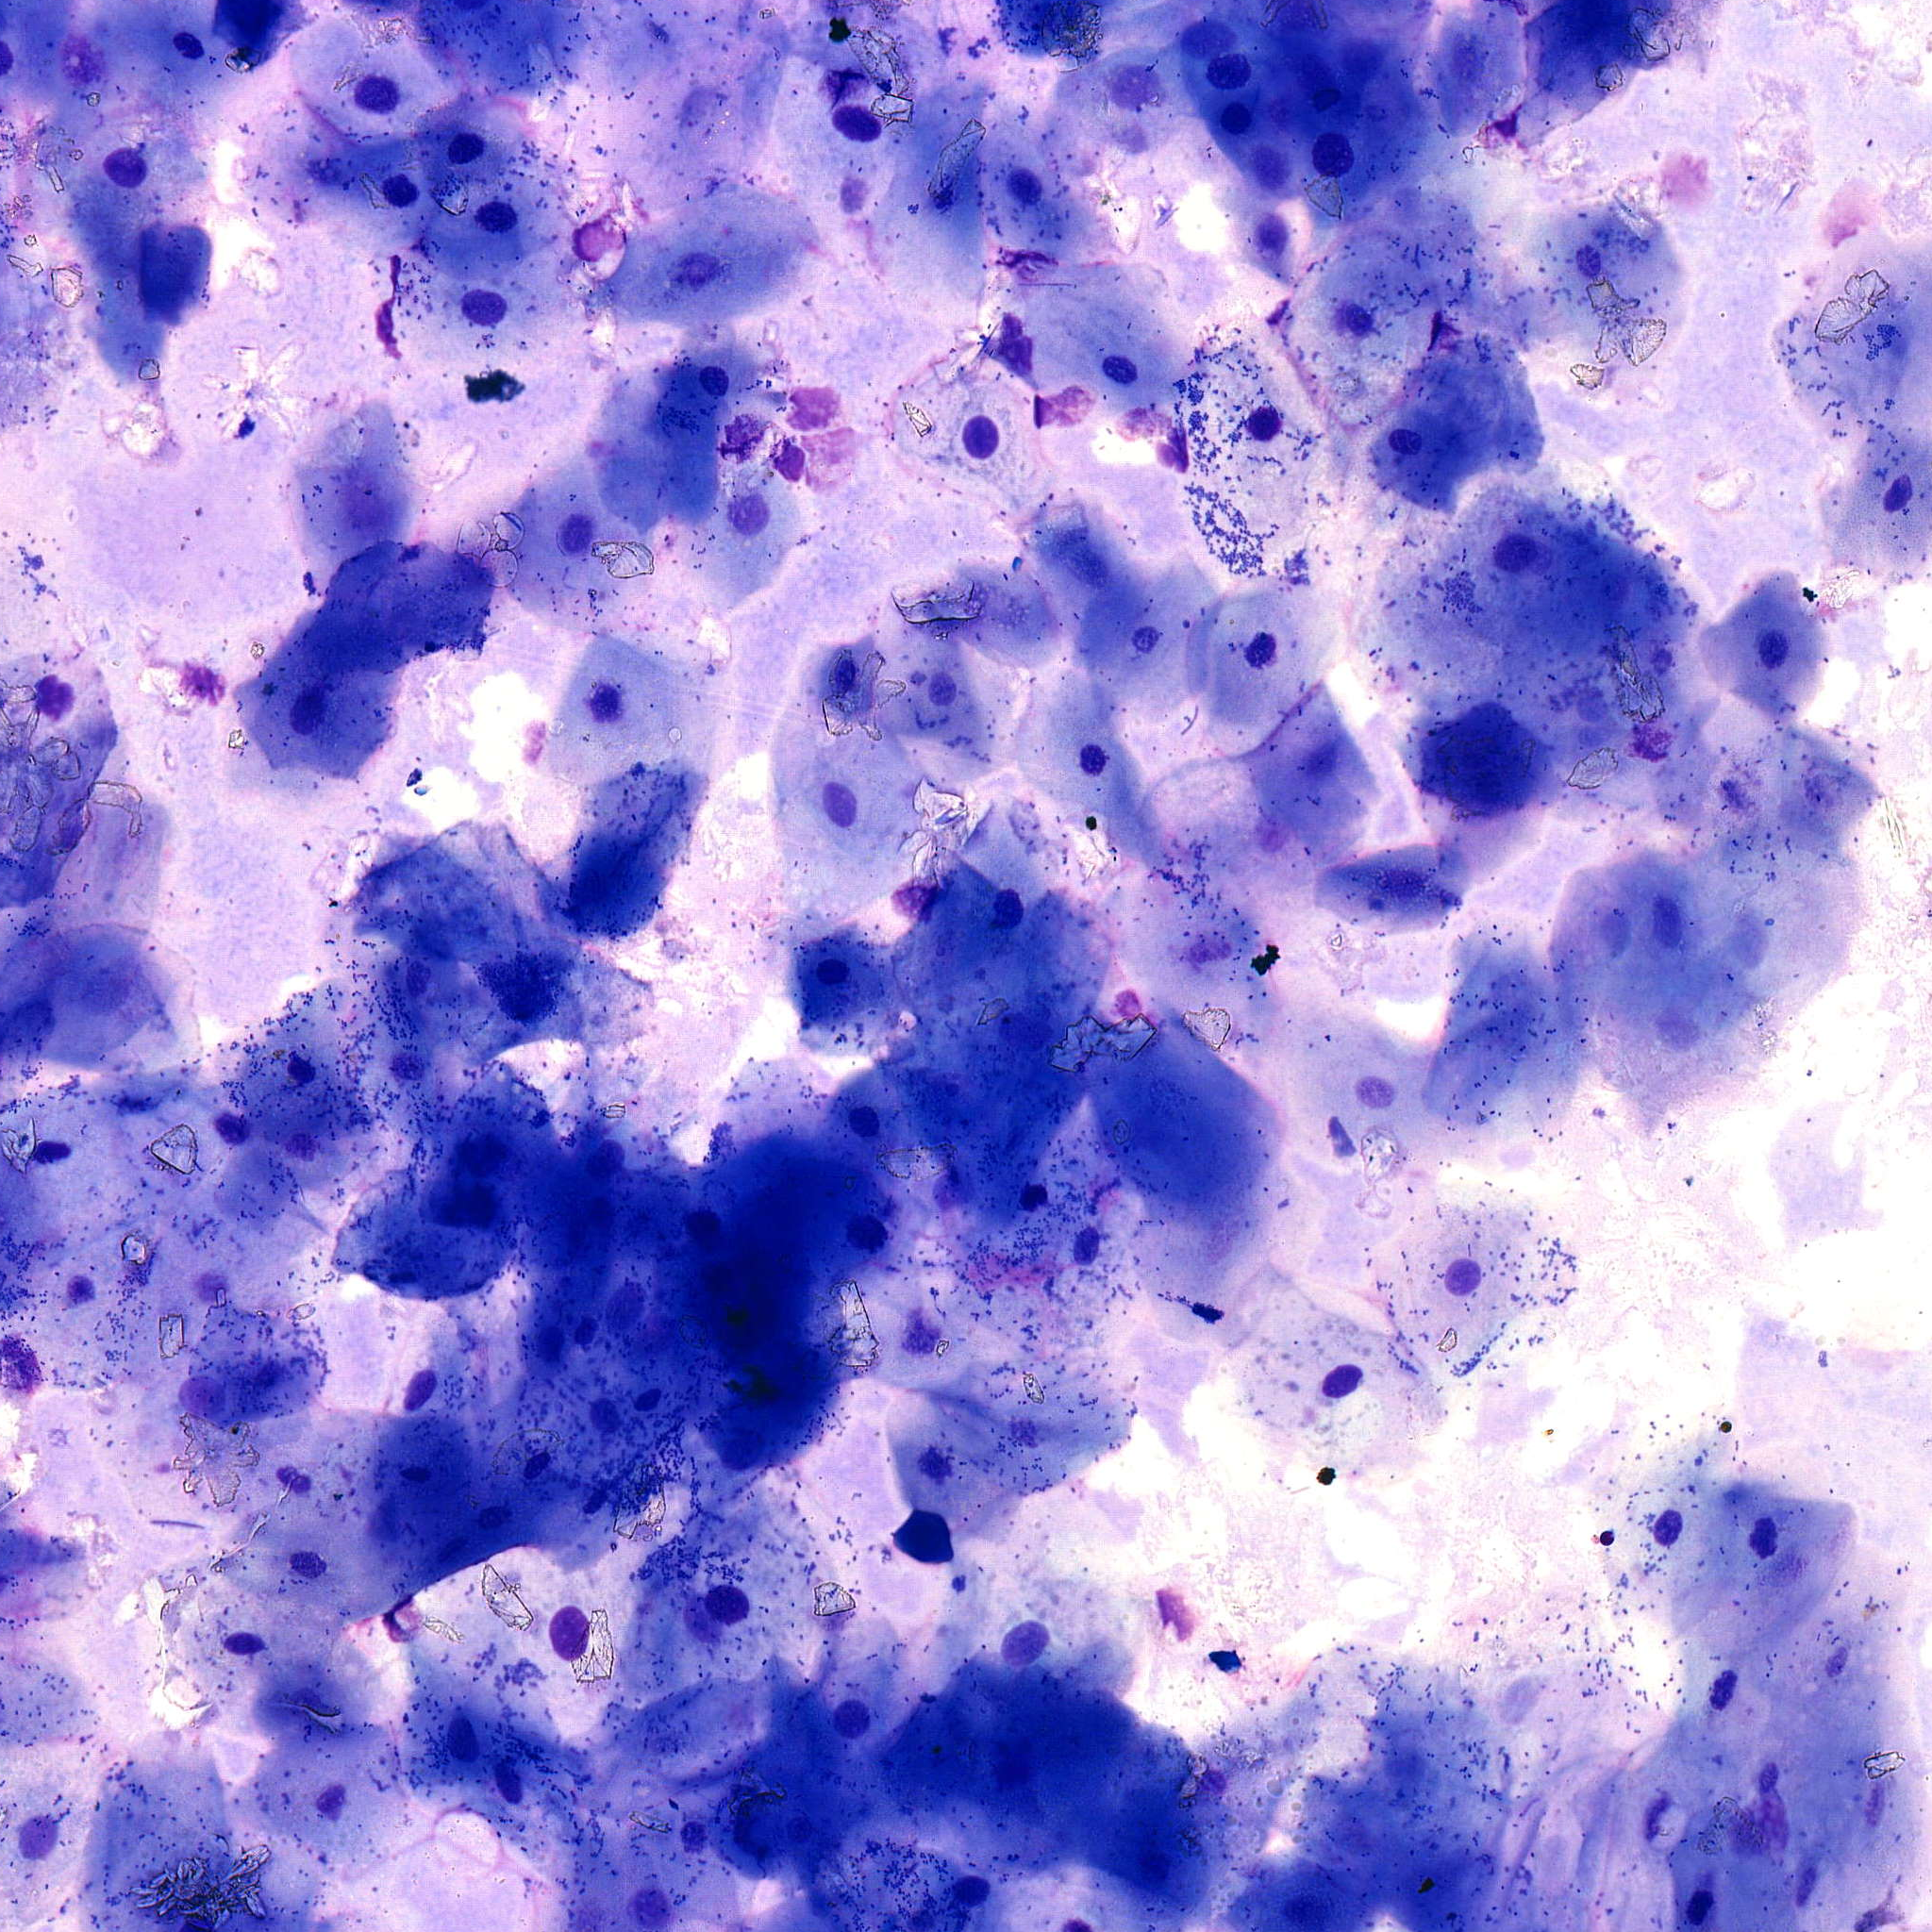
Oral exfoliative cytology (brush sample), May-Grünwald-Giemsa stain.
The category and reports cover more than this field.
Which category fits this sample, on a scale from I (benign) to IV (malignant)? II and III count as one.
Category II or III: changes from mild to suspicious, short of a definite malignant diagnosis.
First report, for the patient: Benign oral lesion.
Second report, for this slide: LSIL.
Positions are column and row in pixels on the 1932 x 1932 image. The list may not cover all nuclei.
Nuclei: column 1210, row 40; column 188, row 44; column 1363, row 65; column 1228, row 71; column 376, row 94; column 1327, row 100; column 1236, row 118; column 857, row 123; column 466, row 148; column 1332, row 154; column 125, row 167; column 1026, row 187; column 400, row 190; column 496, row 216; column 1589, row 261; column 483, row 308; column 1119, row 369; column 713, row 381; column 1264, row 423; column 981, row 437; column 1406, row 441; column 1898, row 494; column 748, row 513; column 576, row 533; column 1517, row 552; column 1146, row 640; column 1259, row 650; column 1773, row 650; column 943, row 689; column 605, row 701; column 308, row 711; column 1093, row 759; column 840, row 804; column 1009, row 909; column 1668, row 924; column 832, row 972; column 301, row 1068; column 1375, row 1092; column 864, row 1122; column 232, row 1128; column 51, row 1153; column 603, row 1160; column 1033, row 1197; column 703, row 1230; column 867, row 1233; column 1087, row 1245; column 1462, row 1277; column 625, row 1307; column 550, row 1343; column 1341, row 1381; column 420, row 1390; column 606, row 1415; column 495, row 1518; column 1763, row 1537; column 308, row 1565; column 726, row 1604; column 244, row 1644; column 851, row 1719; column 462, row 1737; column 508, row 1781; column 331, row 1802; column 800, row 1830; column 694, row 1837; column 971, row 1891; column 652, row 1908